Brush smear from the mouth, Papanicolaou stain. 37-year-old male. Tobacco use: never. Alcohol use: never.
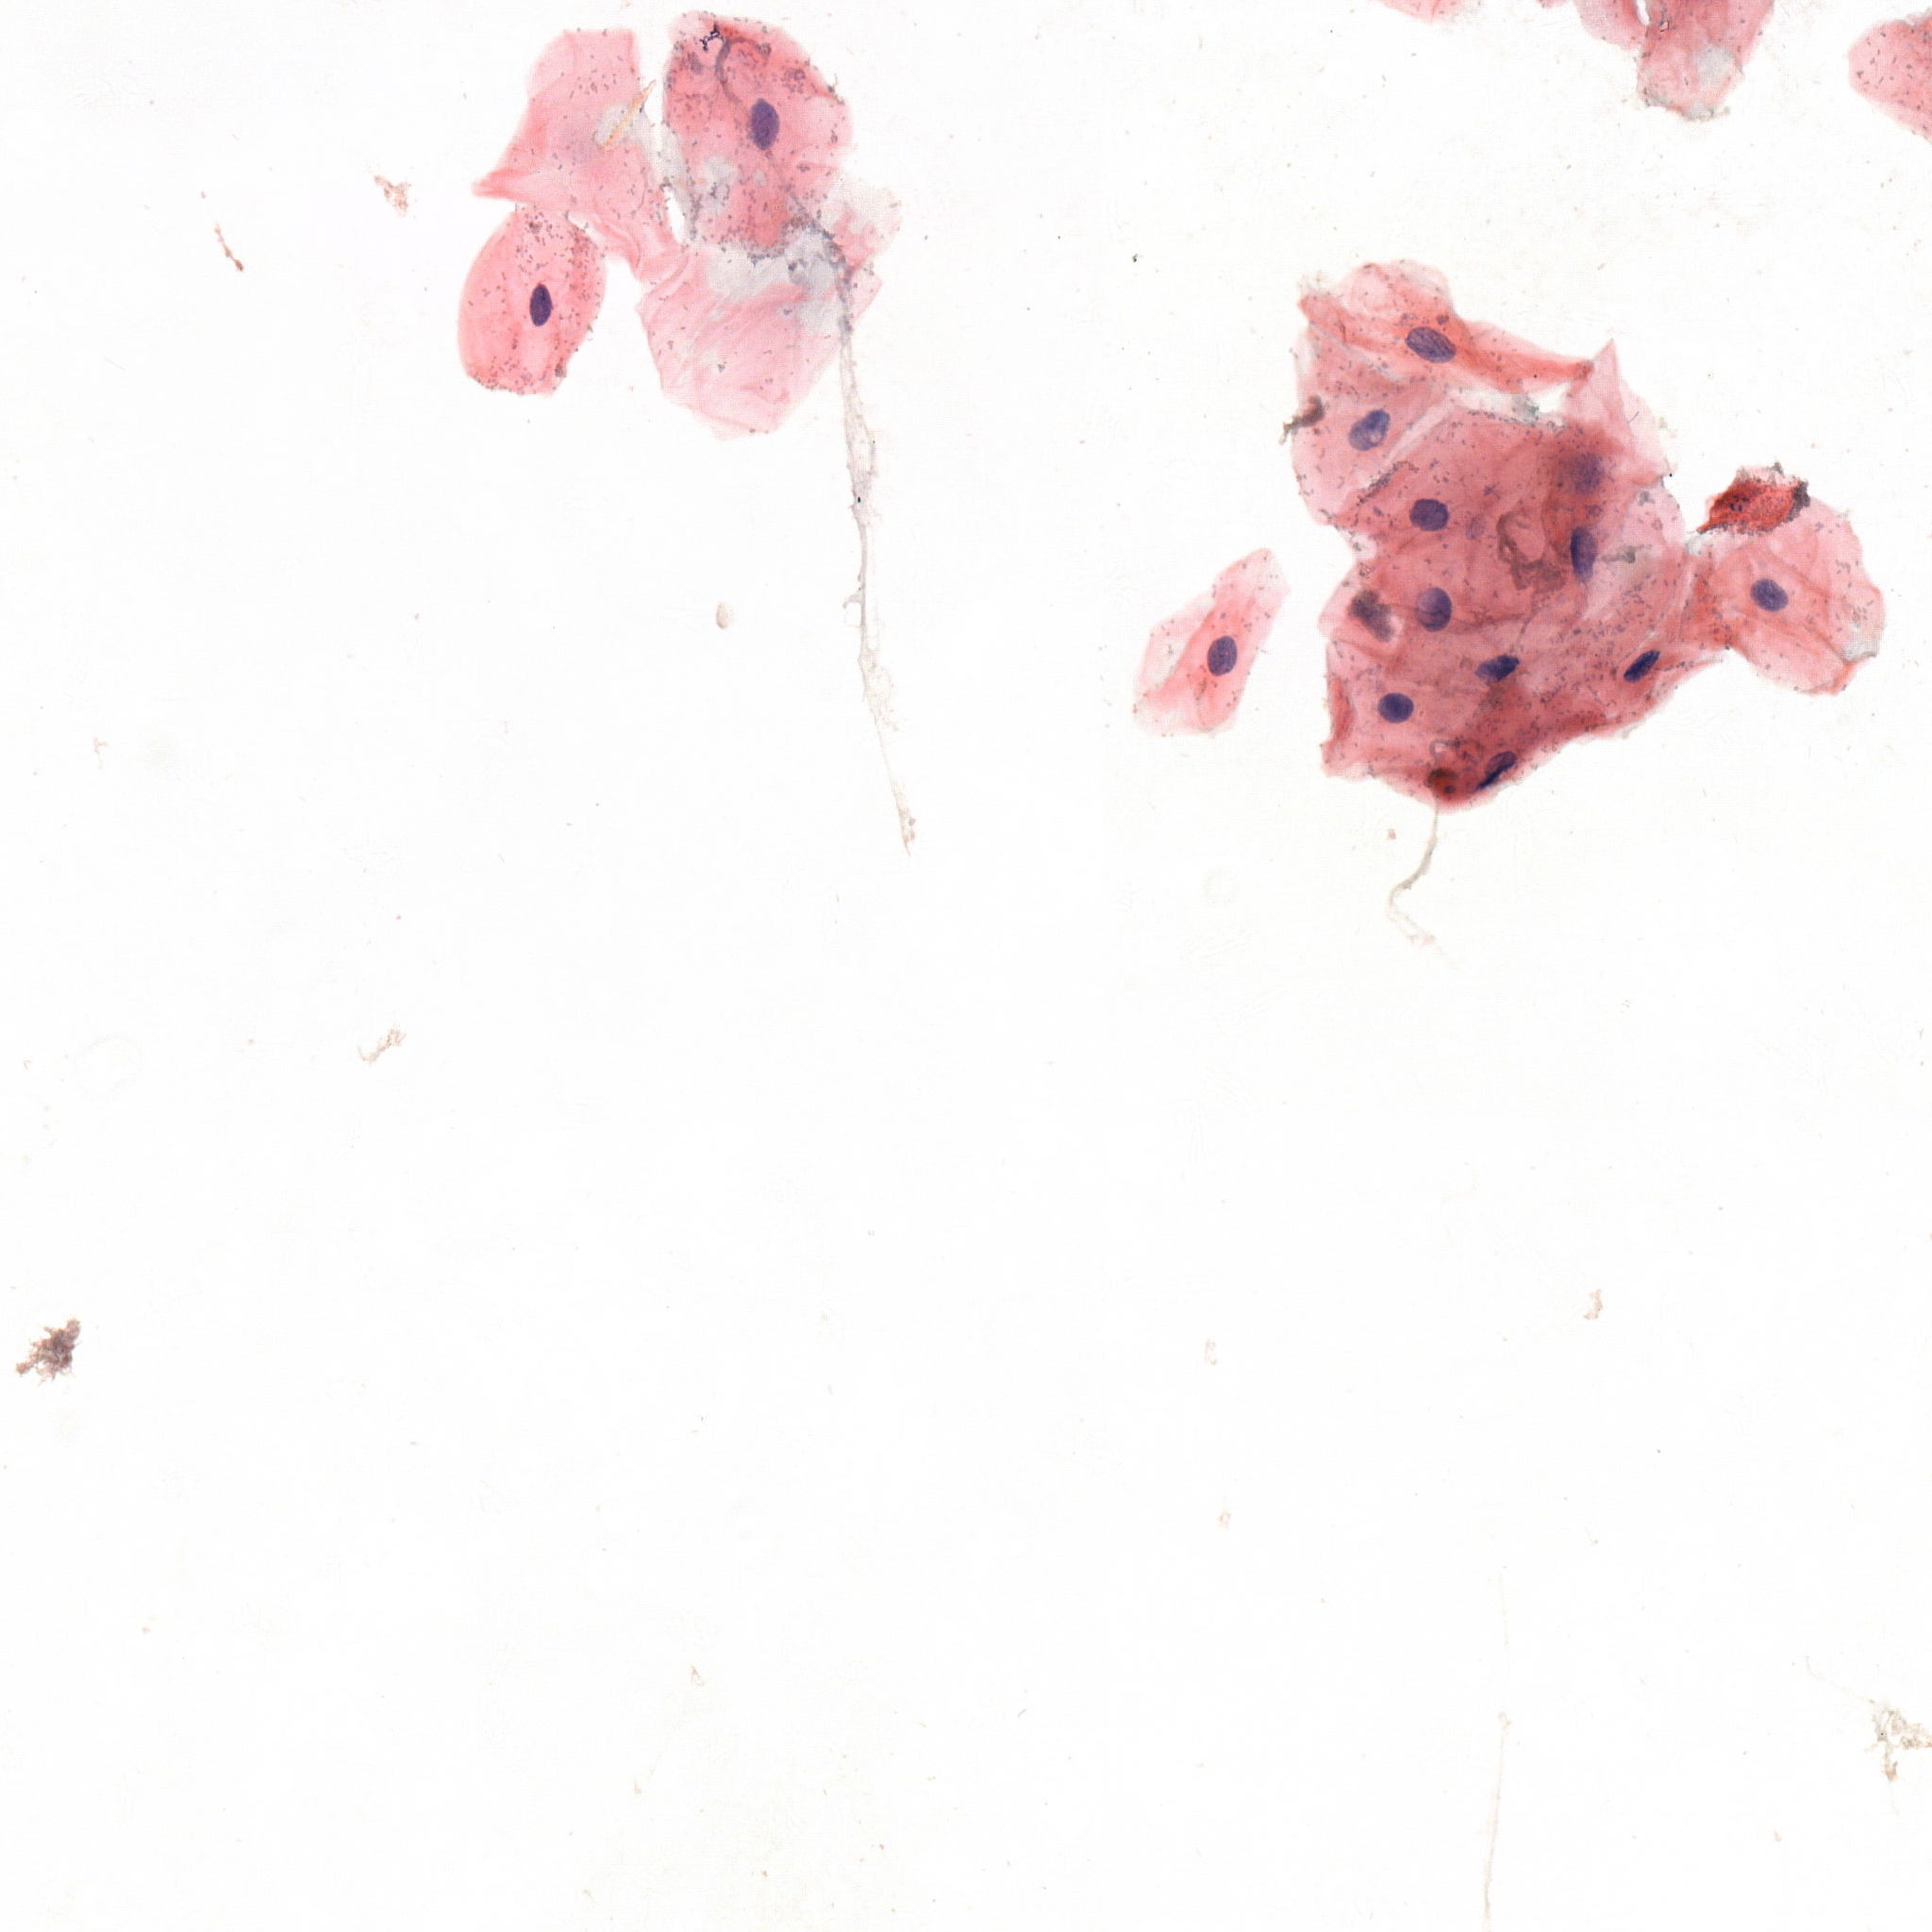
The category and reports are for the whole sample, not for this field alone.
The sample was graded category I on a scale from I to IV: normal or benign squamous epithelial cells, no cytological atypia.
First report, for the patient: Superficial squamous epithelial cells in an amorphous background.
Second report, for this slide: NILM.
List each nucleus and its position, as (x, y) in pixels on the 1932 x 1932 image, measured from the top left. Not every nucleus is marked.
Nuclei: (764, 125); (541, 305); (1431, 344); (1369, 430); (1429, 515); (1583, 554); (1769, 595); (1433, 608); (1222, 655); (1641, 666); (1497, 669); (1396, 708)